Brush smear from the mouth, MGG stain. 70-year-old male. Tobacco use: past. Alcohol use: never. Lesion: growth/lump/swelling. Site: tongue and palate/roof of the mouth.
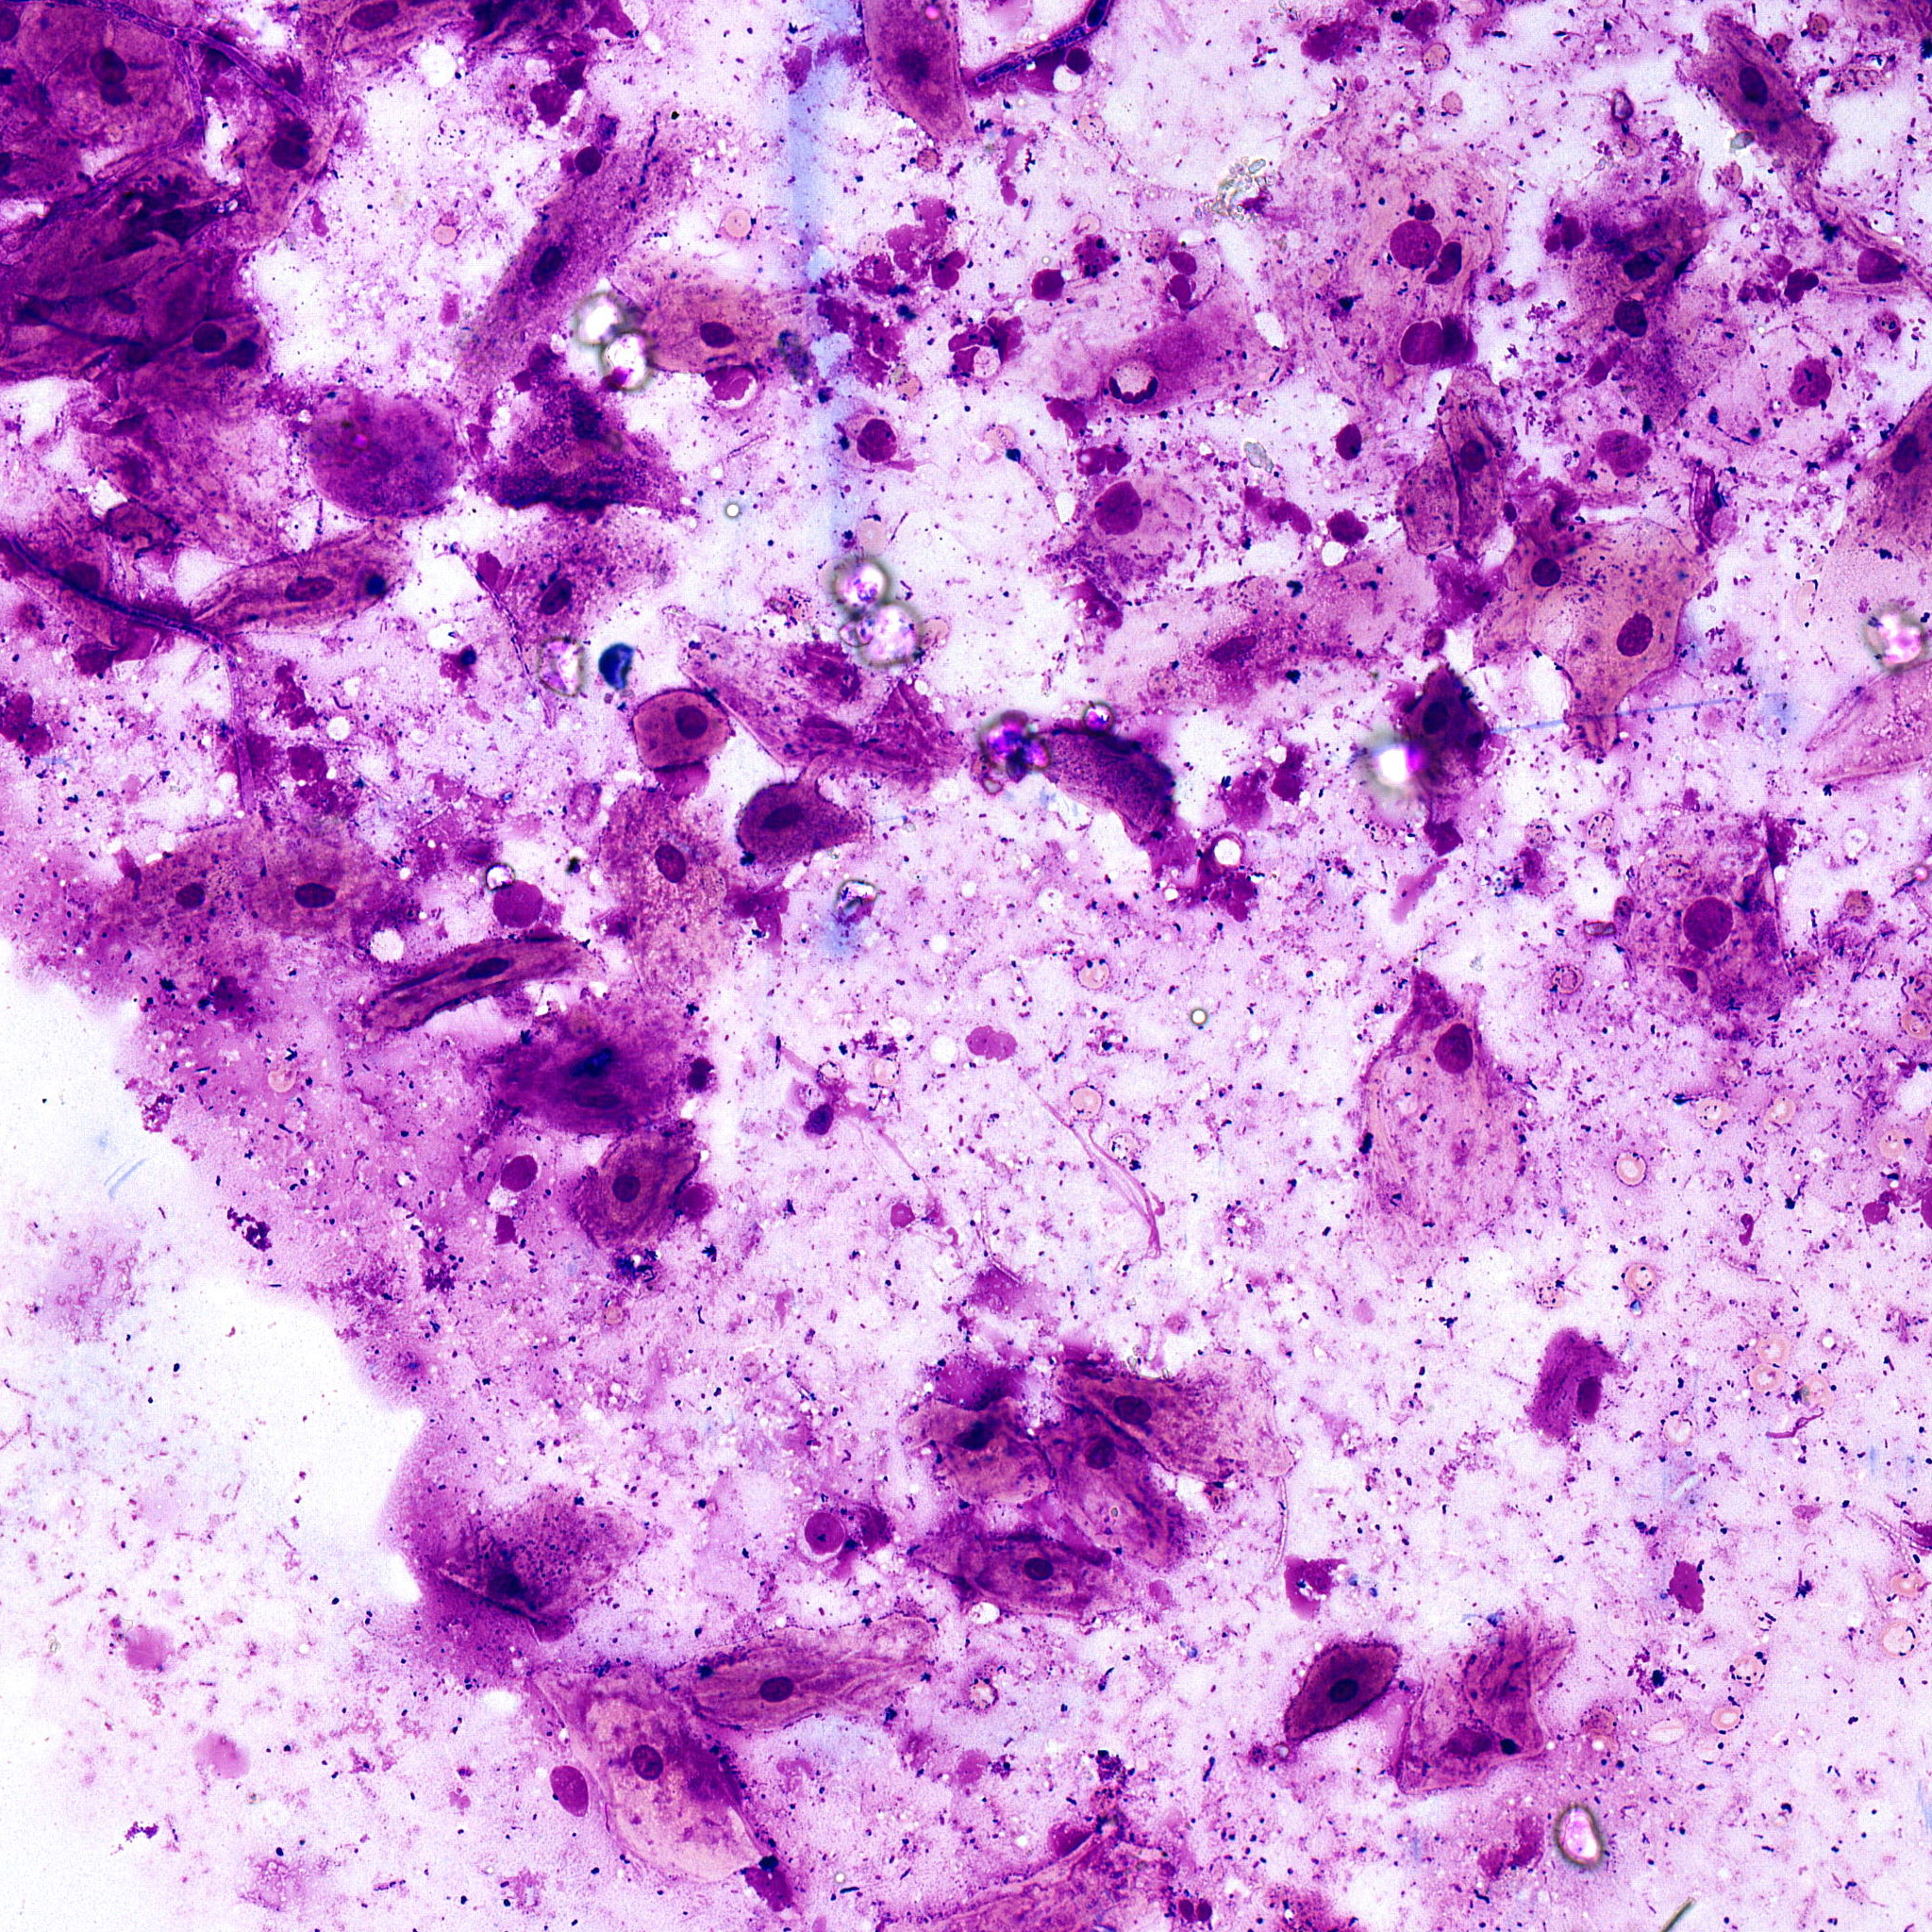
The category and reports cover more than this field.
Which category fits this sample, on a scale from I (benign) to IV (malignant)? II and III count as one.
Category IV: malignant cells with marked atypia.
First report, for the patient: Squamous cell carcinoma.
Second report, for this slide: Bizarre cells are present; SCC.
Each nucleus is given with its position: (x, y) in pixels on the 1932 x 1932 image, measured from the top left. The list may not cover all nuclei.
Nuclei: (374, 16); (9, 25); (913, 66); (108, 67); (1753, 85); (1414, 244); (547, 266); (1879, 267); (1630, 317); (717, 334); (210, 338); (1423, 343); (1810, 383); (585, 415); (877, 441); (1906, 452); (1473, 455); (1546, 572); (81, 578); (311, 590); (555, 596); (1635, 634); (691, 722); (828, 729); (783, 816); (314, 895); (190, 898); (1707, 924); (488, 967); (1453, 1048); (519, 1173); (625, 1188); (1132, 1410); (977, 1437); (1100, 1452); (824, 1533); (1039, 1569); (777, 1689); (1344, 1690); (647, 1762); (569, 1790)